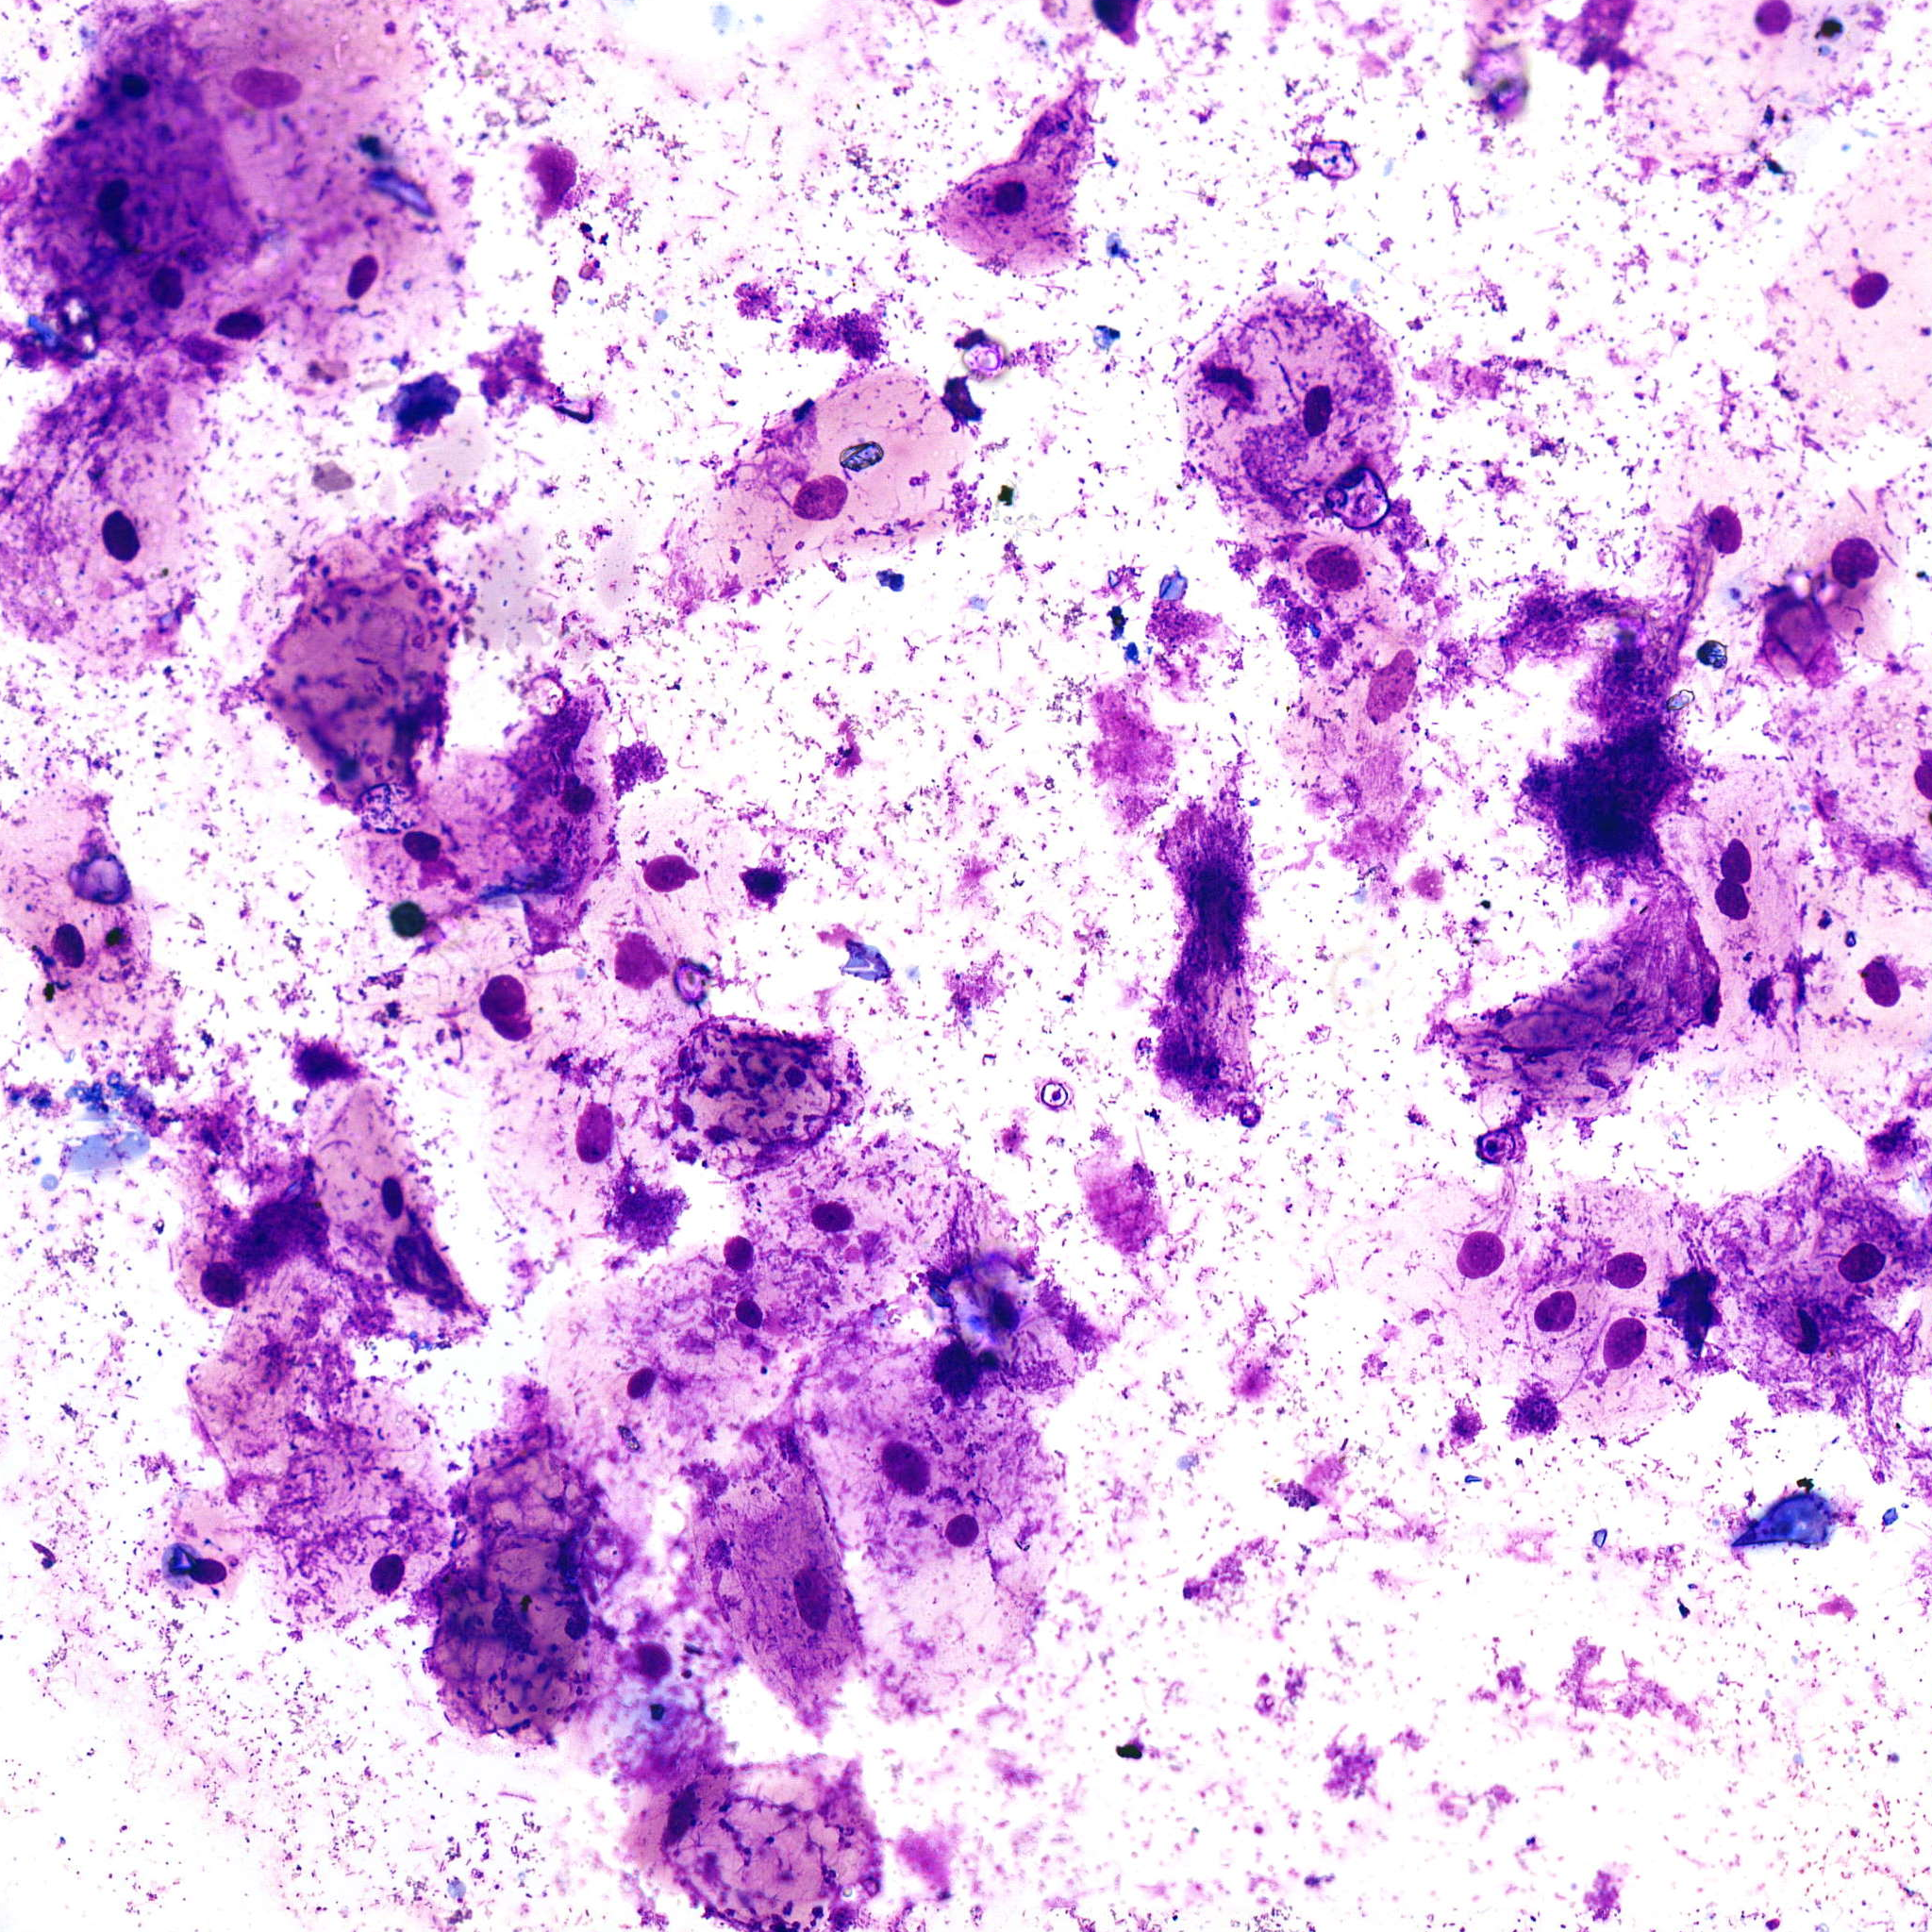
Brush smear from the mouth, MGG stain.
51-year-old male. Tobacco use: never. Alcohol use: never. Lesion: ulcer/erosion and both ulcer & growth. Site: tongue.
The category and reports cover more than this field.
Sample category IV (scale I to IV): malignant cells.
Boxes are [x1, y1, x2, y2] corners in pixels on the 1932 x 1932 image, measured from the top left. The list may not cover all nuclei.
Nuclei: [1754, 0, 1792, 36]; [232, 67, 301, 108]; [992, 180, 1027, 214]; [346, 254, 379, 299]; [149, 270, 183, 306]; [217, 310, 263, 339]; [1305, 387, 1331, 437]; [791, 475, 847, 520]; [101, 509, 140, 561]; [1829, 536, 1879, 589]; [1307, 546, 1361, 595]; [1368, 651, 1414, 721]; [560, 782, 596, 814]; [402, 830, 441, 862]; [1719, 840, 1751, 882]; [1714, 879, 1750, 919]; [388, 900, 429, 938]; [51, 923, 85, 968]; [1860, 958, 1900, 1007]; [485, 974, 525, 1015]; [576, 1104, 613, 1161]; [380, 1176, 405, 1219]; [809, 1201, 854, 1232]; [723, 1235, 755, 1273]; [1457, 1230, 1505, 1278]; [1837, 1241, 1885, 1284]; [1604, 1252, 1646, 1289]; [201, 1262, 245, 1307]; [1533, 1291, 1576, 1332]; [734, 1298, 763, 1328]; [1602, 1317, 1647, 1370]; [935, 1342, 982, 1403]; [884, 1441, 927, 1496]; [947, 1515, 979, 1547]; [370, 1553, 405, 1595]; [794, 1568, 830, 1631]; [564, 1604, 592, 1639]; [634, 1641, 674, 1680]
Patient's initial cytology report: Squamous cell carcinoma.
Review of this slide: Cell quantity scant; SCC.